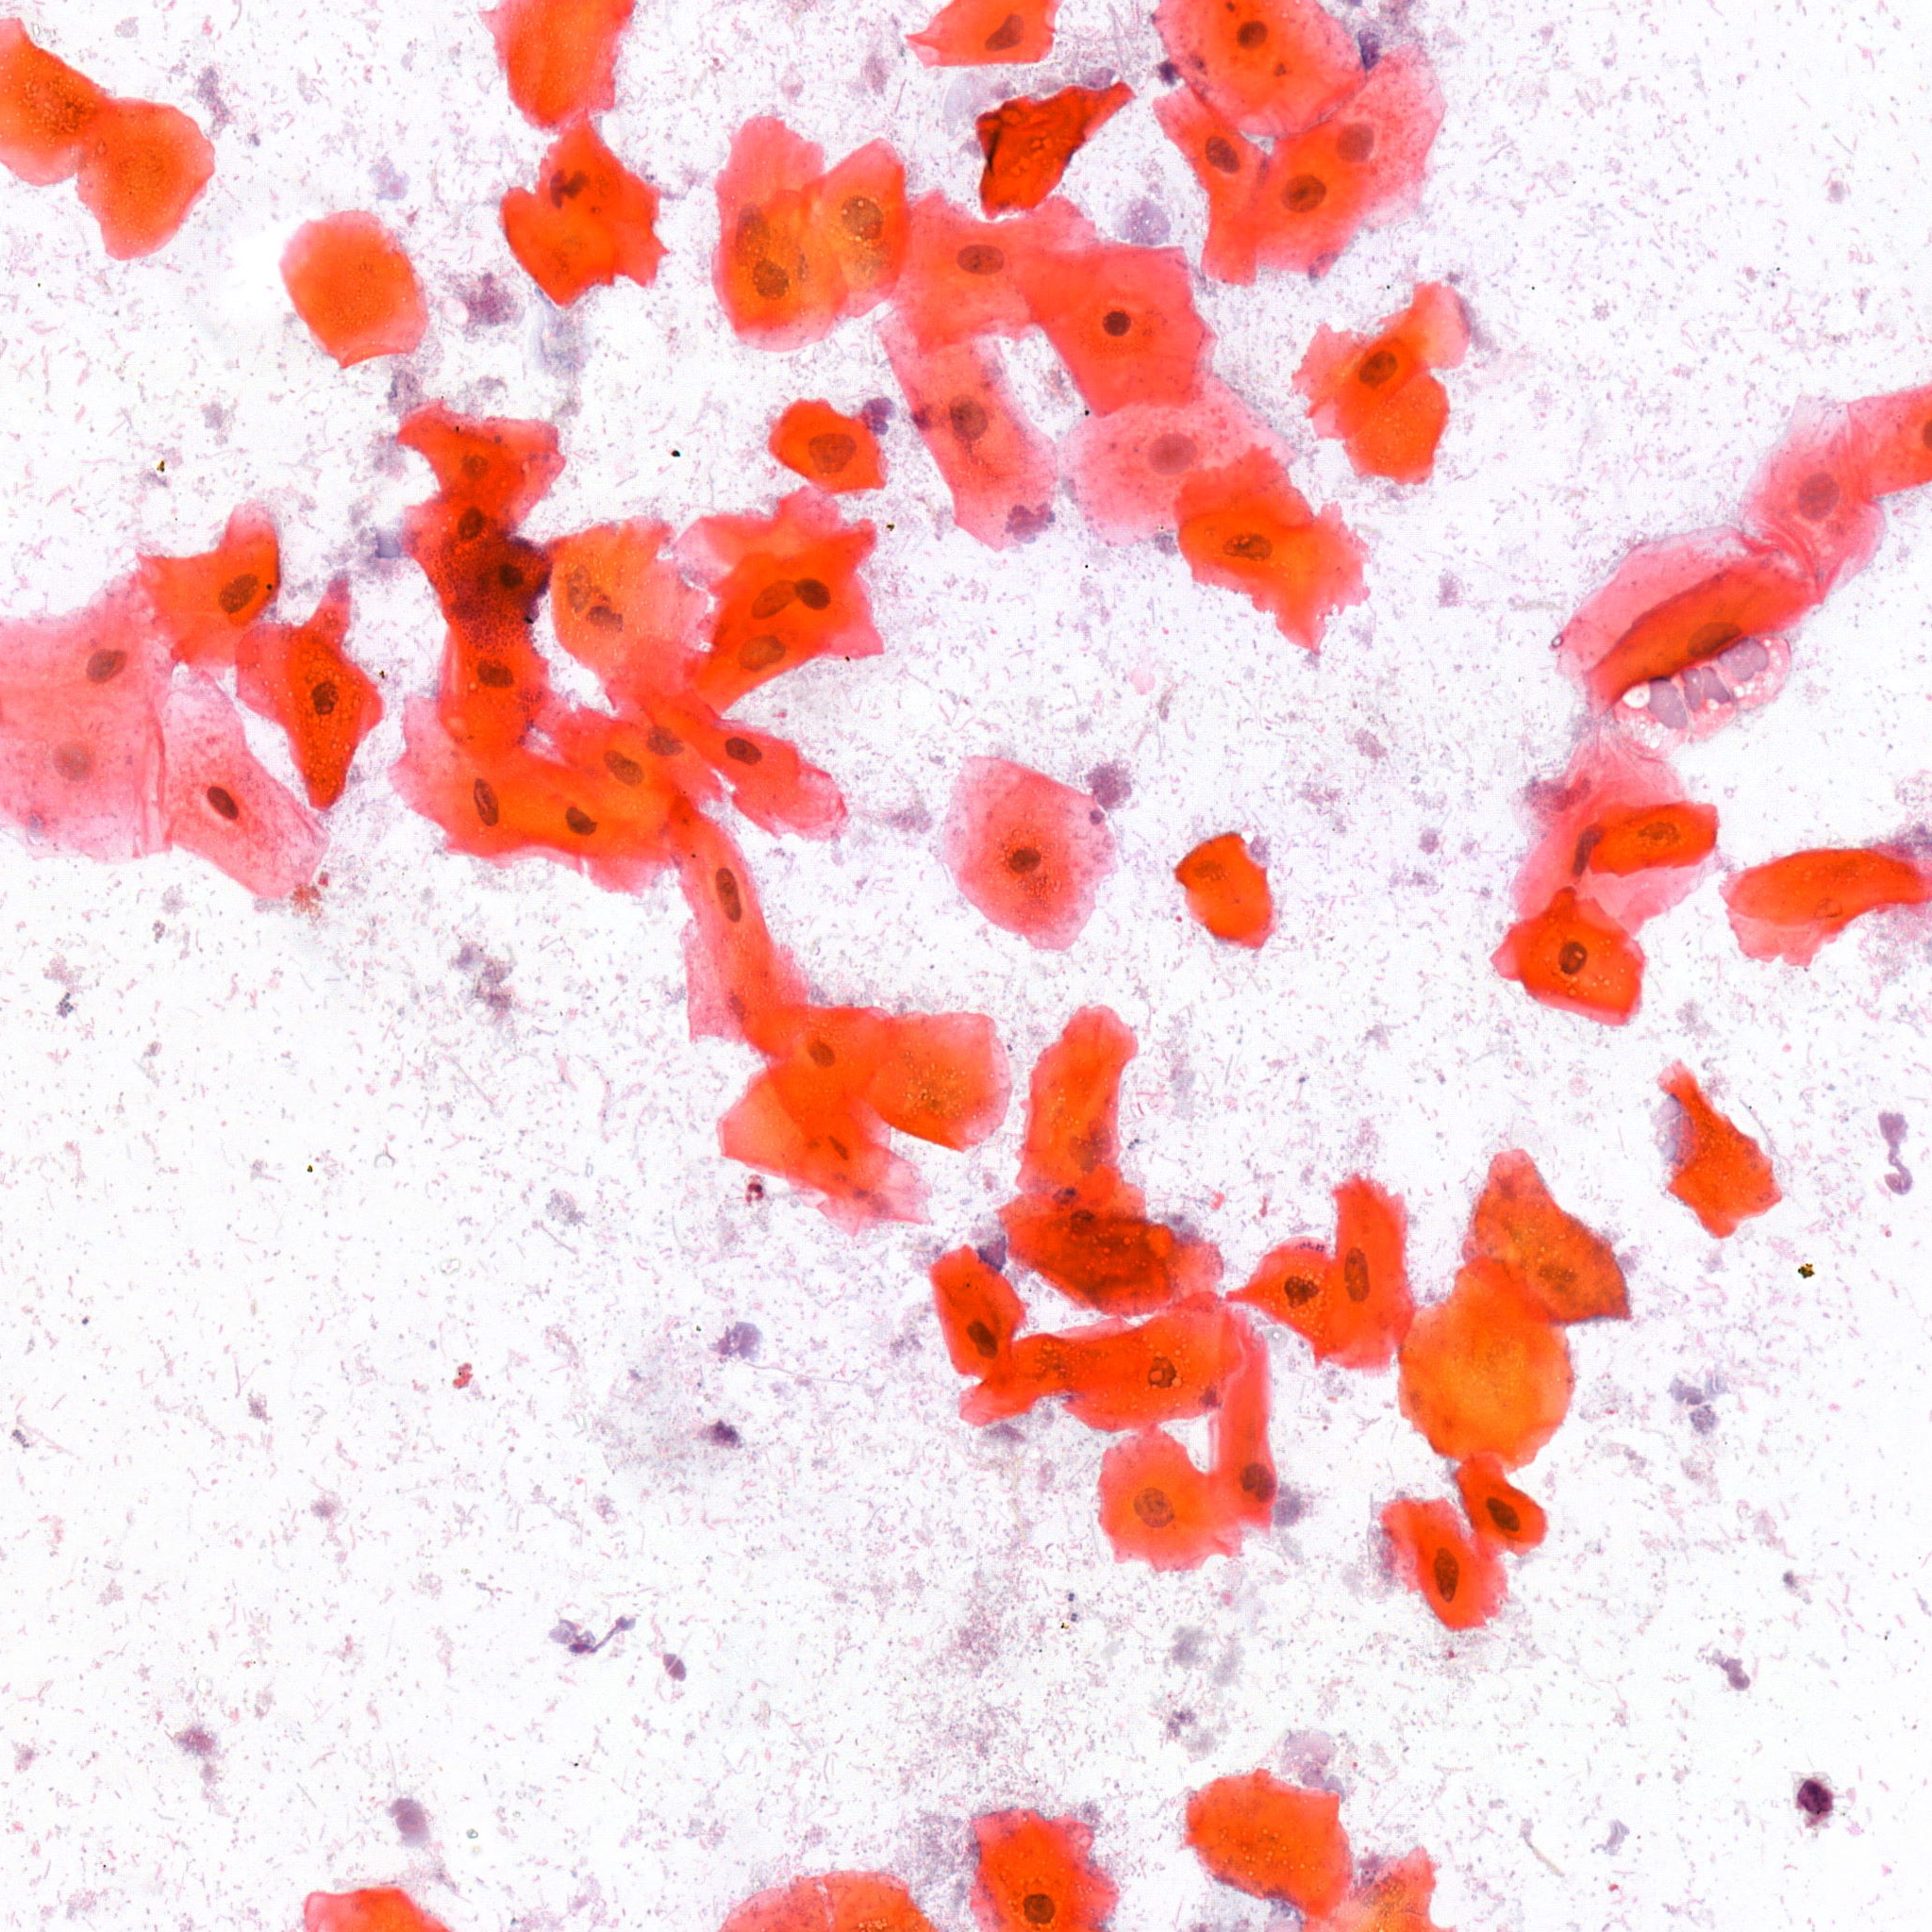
Brush smear from the mouth, Papanicolaou stain.
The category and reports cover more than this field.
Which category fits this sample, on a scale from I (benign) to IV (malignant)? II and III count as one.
Category I: benign squamous cells without atypia.
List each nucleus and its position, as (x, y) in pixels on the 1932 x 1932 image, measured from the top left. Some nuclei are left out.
Nuclei: (1005, 33); (1252, 35); (1356, 142); (1222, 154); (1303, 193); (862, 217); (752, 238); (982, 261); (770, 282); (1116, 324); (1378, 370); (968, 419); (833, 454); (1173, 454); (476, 466); (1817, 498); (470, 524); (1247, 548); (511, 576); (578, 589); (239, 594); (815, 595); (774, 600); (605, 619); (1715, 640); (761, 655); (107, 667); (496, 674); (325, 698); (665, 741); (743, 752); (73, 761); (624, 768); (486, 802); (222, 804); (581, 822); (1657, 831); (1588, 851); (1025, 860); (1207, 871); (729, 896); (1572, 958); (821, 1054); (1083, 1223); (1557, 1274); (1358, 1275); (1300, 1293); (982, 1340); (1162, 1372); (1257, 1482); (1154, 1507); (1502, 1515); (1447, 1576); (1039, 1908)
Patient's initial cytology report: Focal dense lymphocytic infiltrate with fibrosis.
Review of this slide: Normal, cluster.